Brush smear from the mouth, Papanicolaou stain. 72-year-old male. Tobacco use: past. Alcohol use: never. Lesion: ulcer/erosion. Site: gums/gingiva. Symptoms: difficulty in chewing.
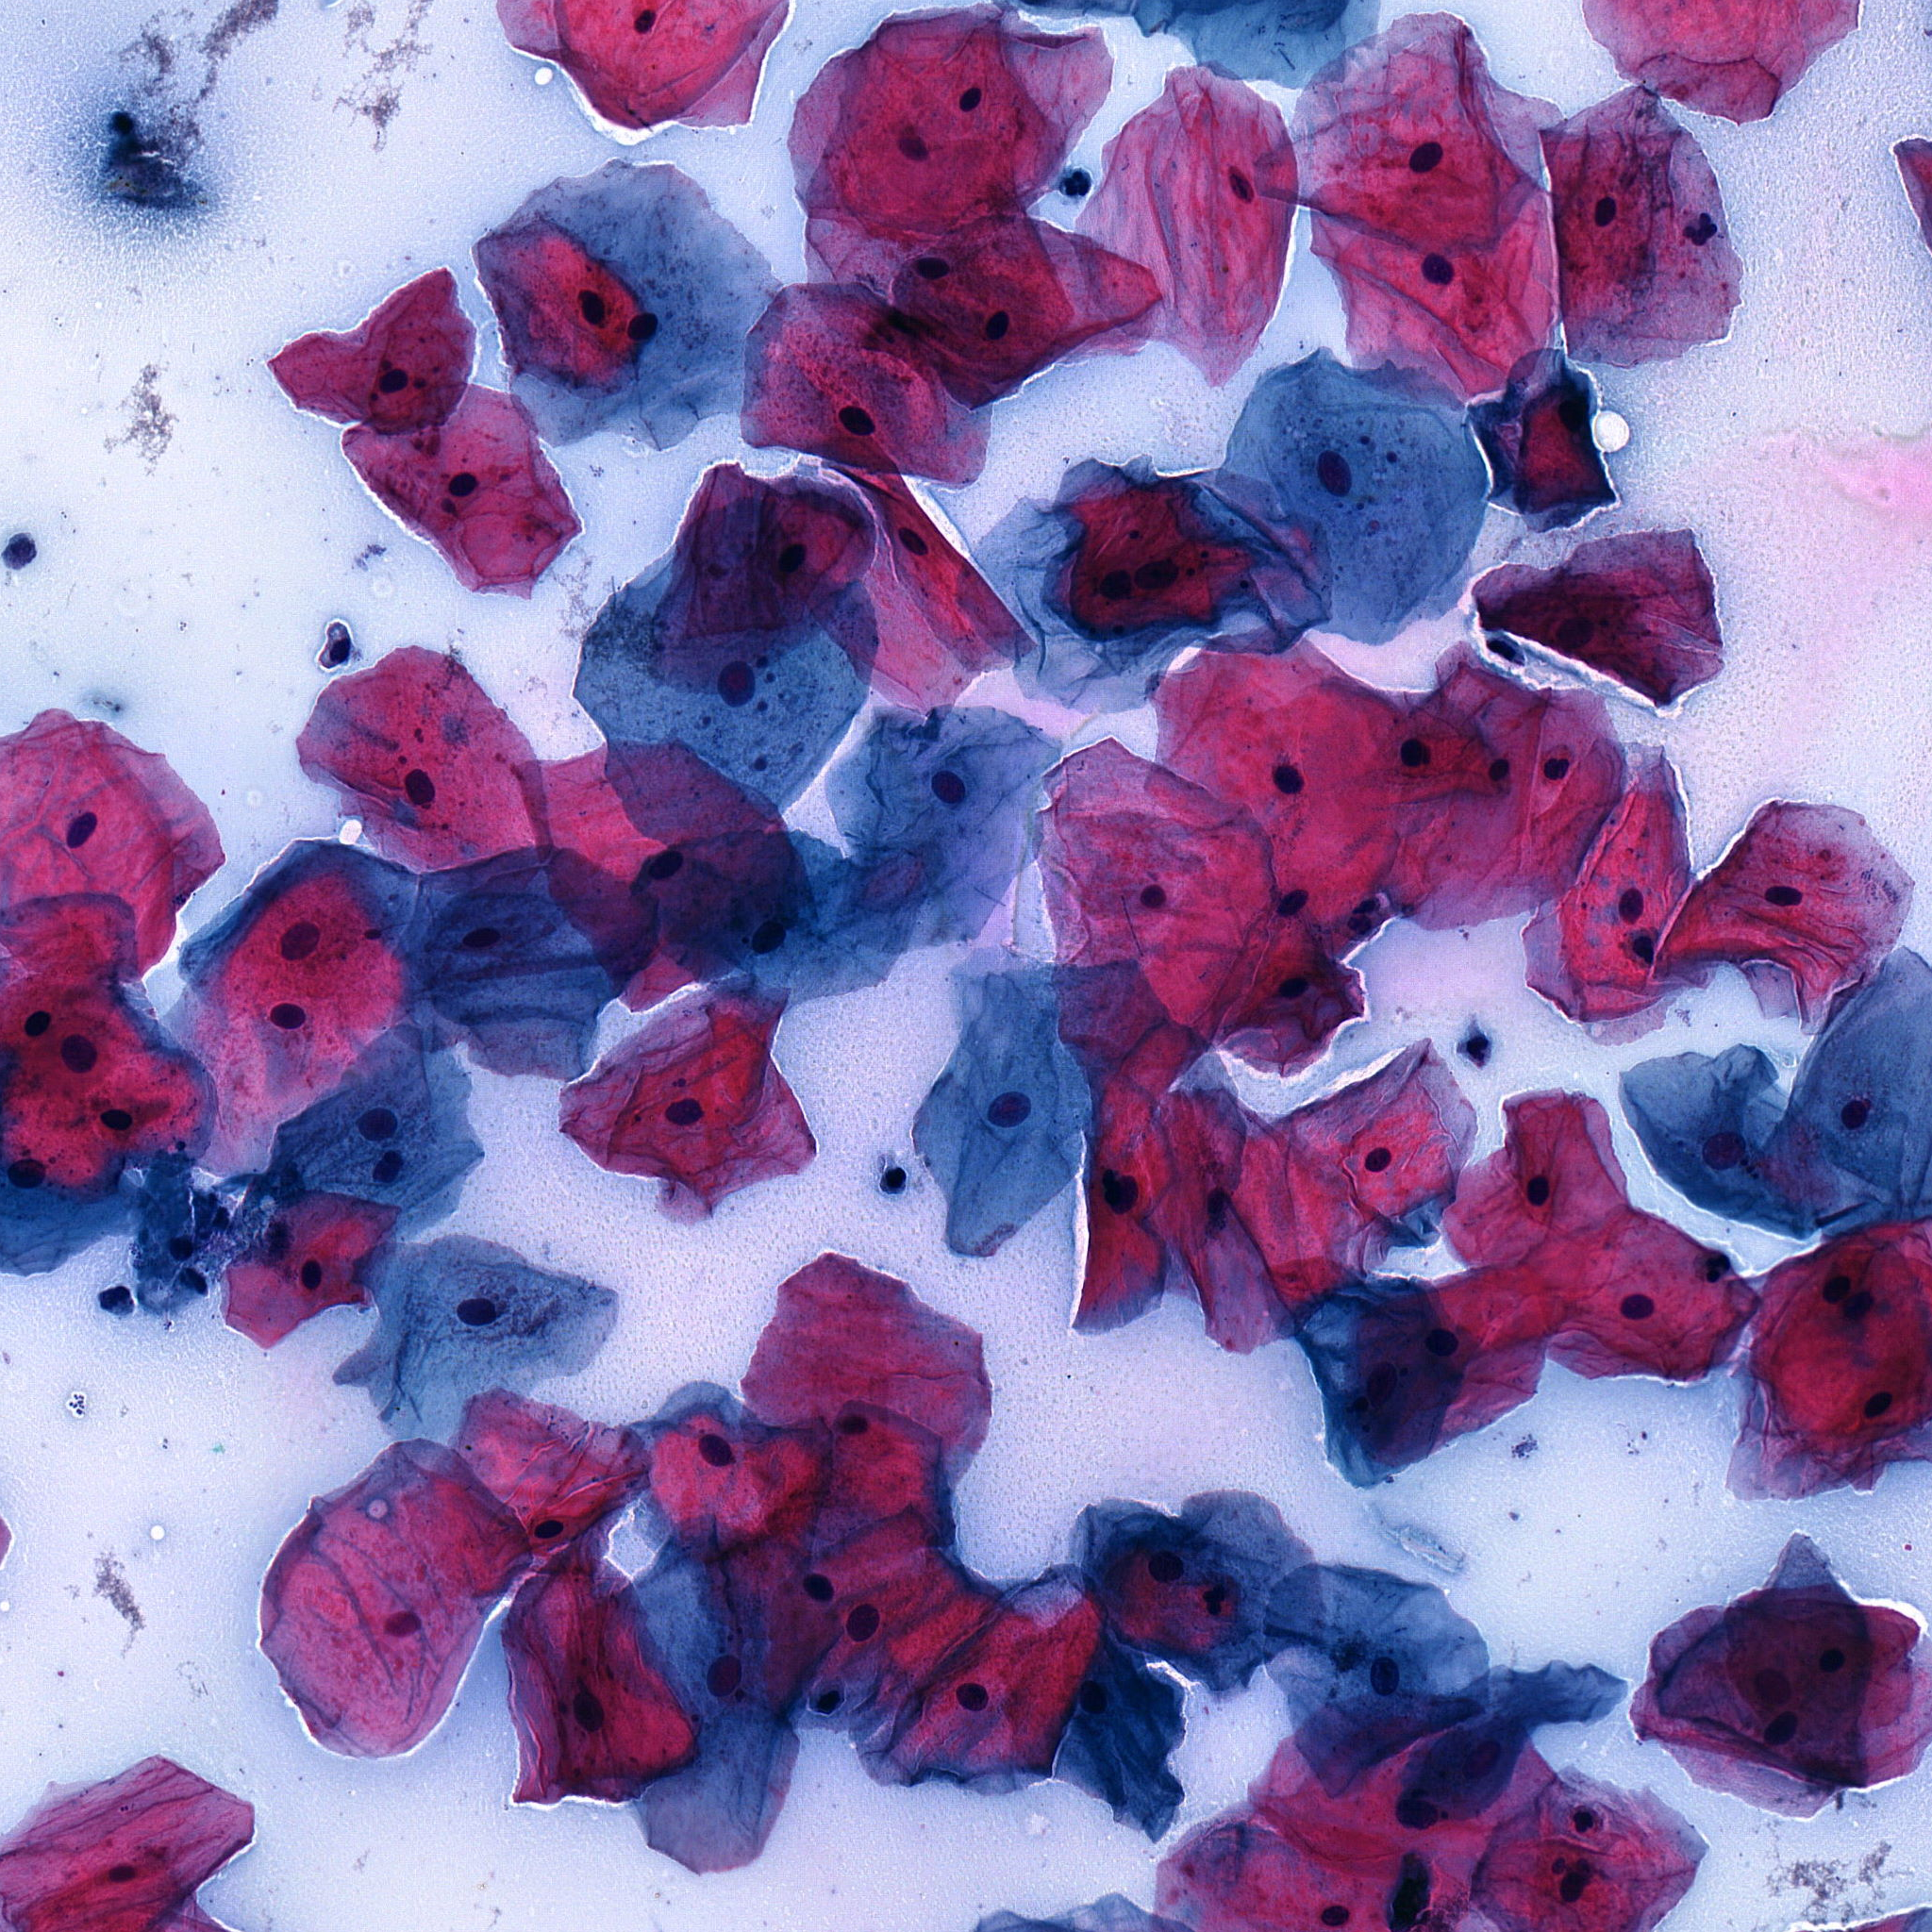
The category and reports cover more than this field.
Cytological category of the sample: I of IV, benign squamous cells without atypia.
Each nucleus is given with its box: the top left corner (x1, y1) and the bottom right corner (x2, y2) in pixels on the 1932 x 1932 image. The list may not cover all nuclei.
Nuclei: x1=633, y1=8, x2=656, y2=33; x1=958, y1=87, x2=981, y2=111; x1=898, y1=127, x2=928, y2=160; x1=1408, y1=142, x2=1442, y2=173; x1=1227, y1=166, x2=1253, y2=203; x1=1594, y1=196, x2=1617, y2=226; x1=914, y1=256, x2=950, y2=280; x1=1421, y1=253, x2=1454, y2=286; x1=578, y1=291, x2=606, y2=326; x1=985, y1=310, x2=1008, y2=341; x1=627, y1=311, x2=658, y2=341; x1=377, y1=368, x2=408, y2=393; x1=838, y1=406, x2=874, y2=435; x1=1316, y1=450, x2=1352, y2=496; x1=448, y1=472, x2=477, y2=496; x1=898, y1=527, x2=927, y2=555; x1=777, y1=543, x2=806, y2=574; x1=1135, y1=559, x2=1177, y2=591; x1=1100, y1=570, x2=1131, y2=600; x1=1557, y1=618, x2=1593, y2=647; x1=716, y1=660, x2=756, y2=707; x1=1399, y1=738, x2=1430, y2=768; x1=1543, y1=758, x2=1570, y2=779; x1=1488, y1=758, x2=1509, y2=782; x1=1273, y1=763, x2=1304, y2=794; x1=404, y1=769, x2=434, y2=807; x1=930, y1=770, x2=966, y2=806; x1=65, y1=811, x2=97, y2=849; x1=641, y1=849, x2=683, y2=880; x1=1764, y1=885, x2=1802, y2=907; x1=1140, y1=885, x2=1165, y2=908; x1=1276, y1=890, x2=1307, y2=916; x1=1618, y1=888, x2=1644, y2=921; x1=751, y1=919, x2=786, y2=954; x1=464, y1=928, x2=500, y2=945; x1=280, y1=921, x2=320, y2=960; x1=1278, y1=975, x2=1307, y2=998; x1=269, y1=1003, x2=306, y2=1030; x1=60, y1=1034, x2=97, y2=1073; x1=986, y1=1091, x2=1031, y2=1127; x1=664, y1=1098, x2=704, y2=1125; x1=1840, y1=1098, x2=1871, y2=1130; x1=102, y1=1111, x2=132, y2=1130; x1=358, y1=1108, x2=397, y2=1141; x1=1702, y1=1131, x2=1745, y2=1170; x1=1364, y1=1147, x2=1391, y2=1172; x1=6, y1=1158, x2=45, y2=1188; x1=1525, y1=1175, x2=1549, y2=1206; x1=1101, y1=1169, x2=1138, y2=1213; x1=1207, y1=1190, x2=1230, y2=1235; x1=301, y1=1262, x2=321, y2=1289; x1=1822, y1=1276, x2=1850, y2=1302; x1=1845, y1=1291, x2=1873, y2=1319; x1=1620, y1=1293, x2=1654, y2=1320; x1=456, y1=1297, x2=497, y2=1326; x1=1424, y1=1327, x2=1457, y2=1357; x1=1369, y1=1366, x2=1395, y2=1402; x1=1864, y1=1391, x2=1892, y2=1418; x1=841, y1=1416, x2=870, y2=1433; x1=698, y1=1434, x2=734, y2=1466; x1=534, y1=1519, x2=563, y2=1540; x1=1148, y1=1551, x2=1184, y2=1583; x1=803, y1=1574, x2=833, y2=1602; x1=384, y1=1609, x2=421, y2=1636; x1=845, y1=1604, x2=879, y2=1641; x1=1819, y1=1648, x2=1844, y2=1672; x1=1369, y1=1656, x2=1399, y2=1695; x1=707, y1=1655, x2=741, y2=1698; x1=1758, y1=1671, x2=1789, y2=1705; x1=956, y1=1682, x2=988, y2=1710; x1=1078, y1=1680, x2=1107, y2=1713; x1=573, y1=1690, x2=604, y2=1732; x1=1764, y1=1712, x2=1797, y2=1744; x1=1463, y1=1739, x2=1500, y2=1778; x1=1398, y1=1801, x2=1439, y2=1827; x1=109, y1=1867, x2=136, y2=1882; x1=1559, y1=1857, x2=1591, y2=1902; x1=1320, y1=1904, x2=1350, y2=1926
First report, for the patient: Normal.
Second report, for this slide: NILM.